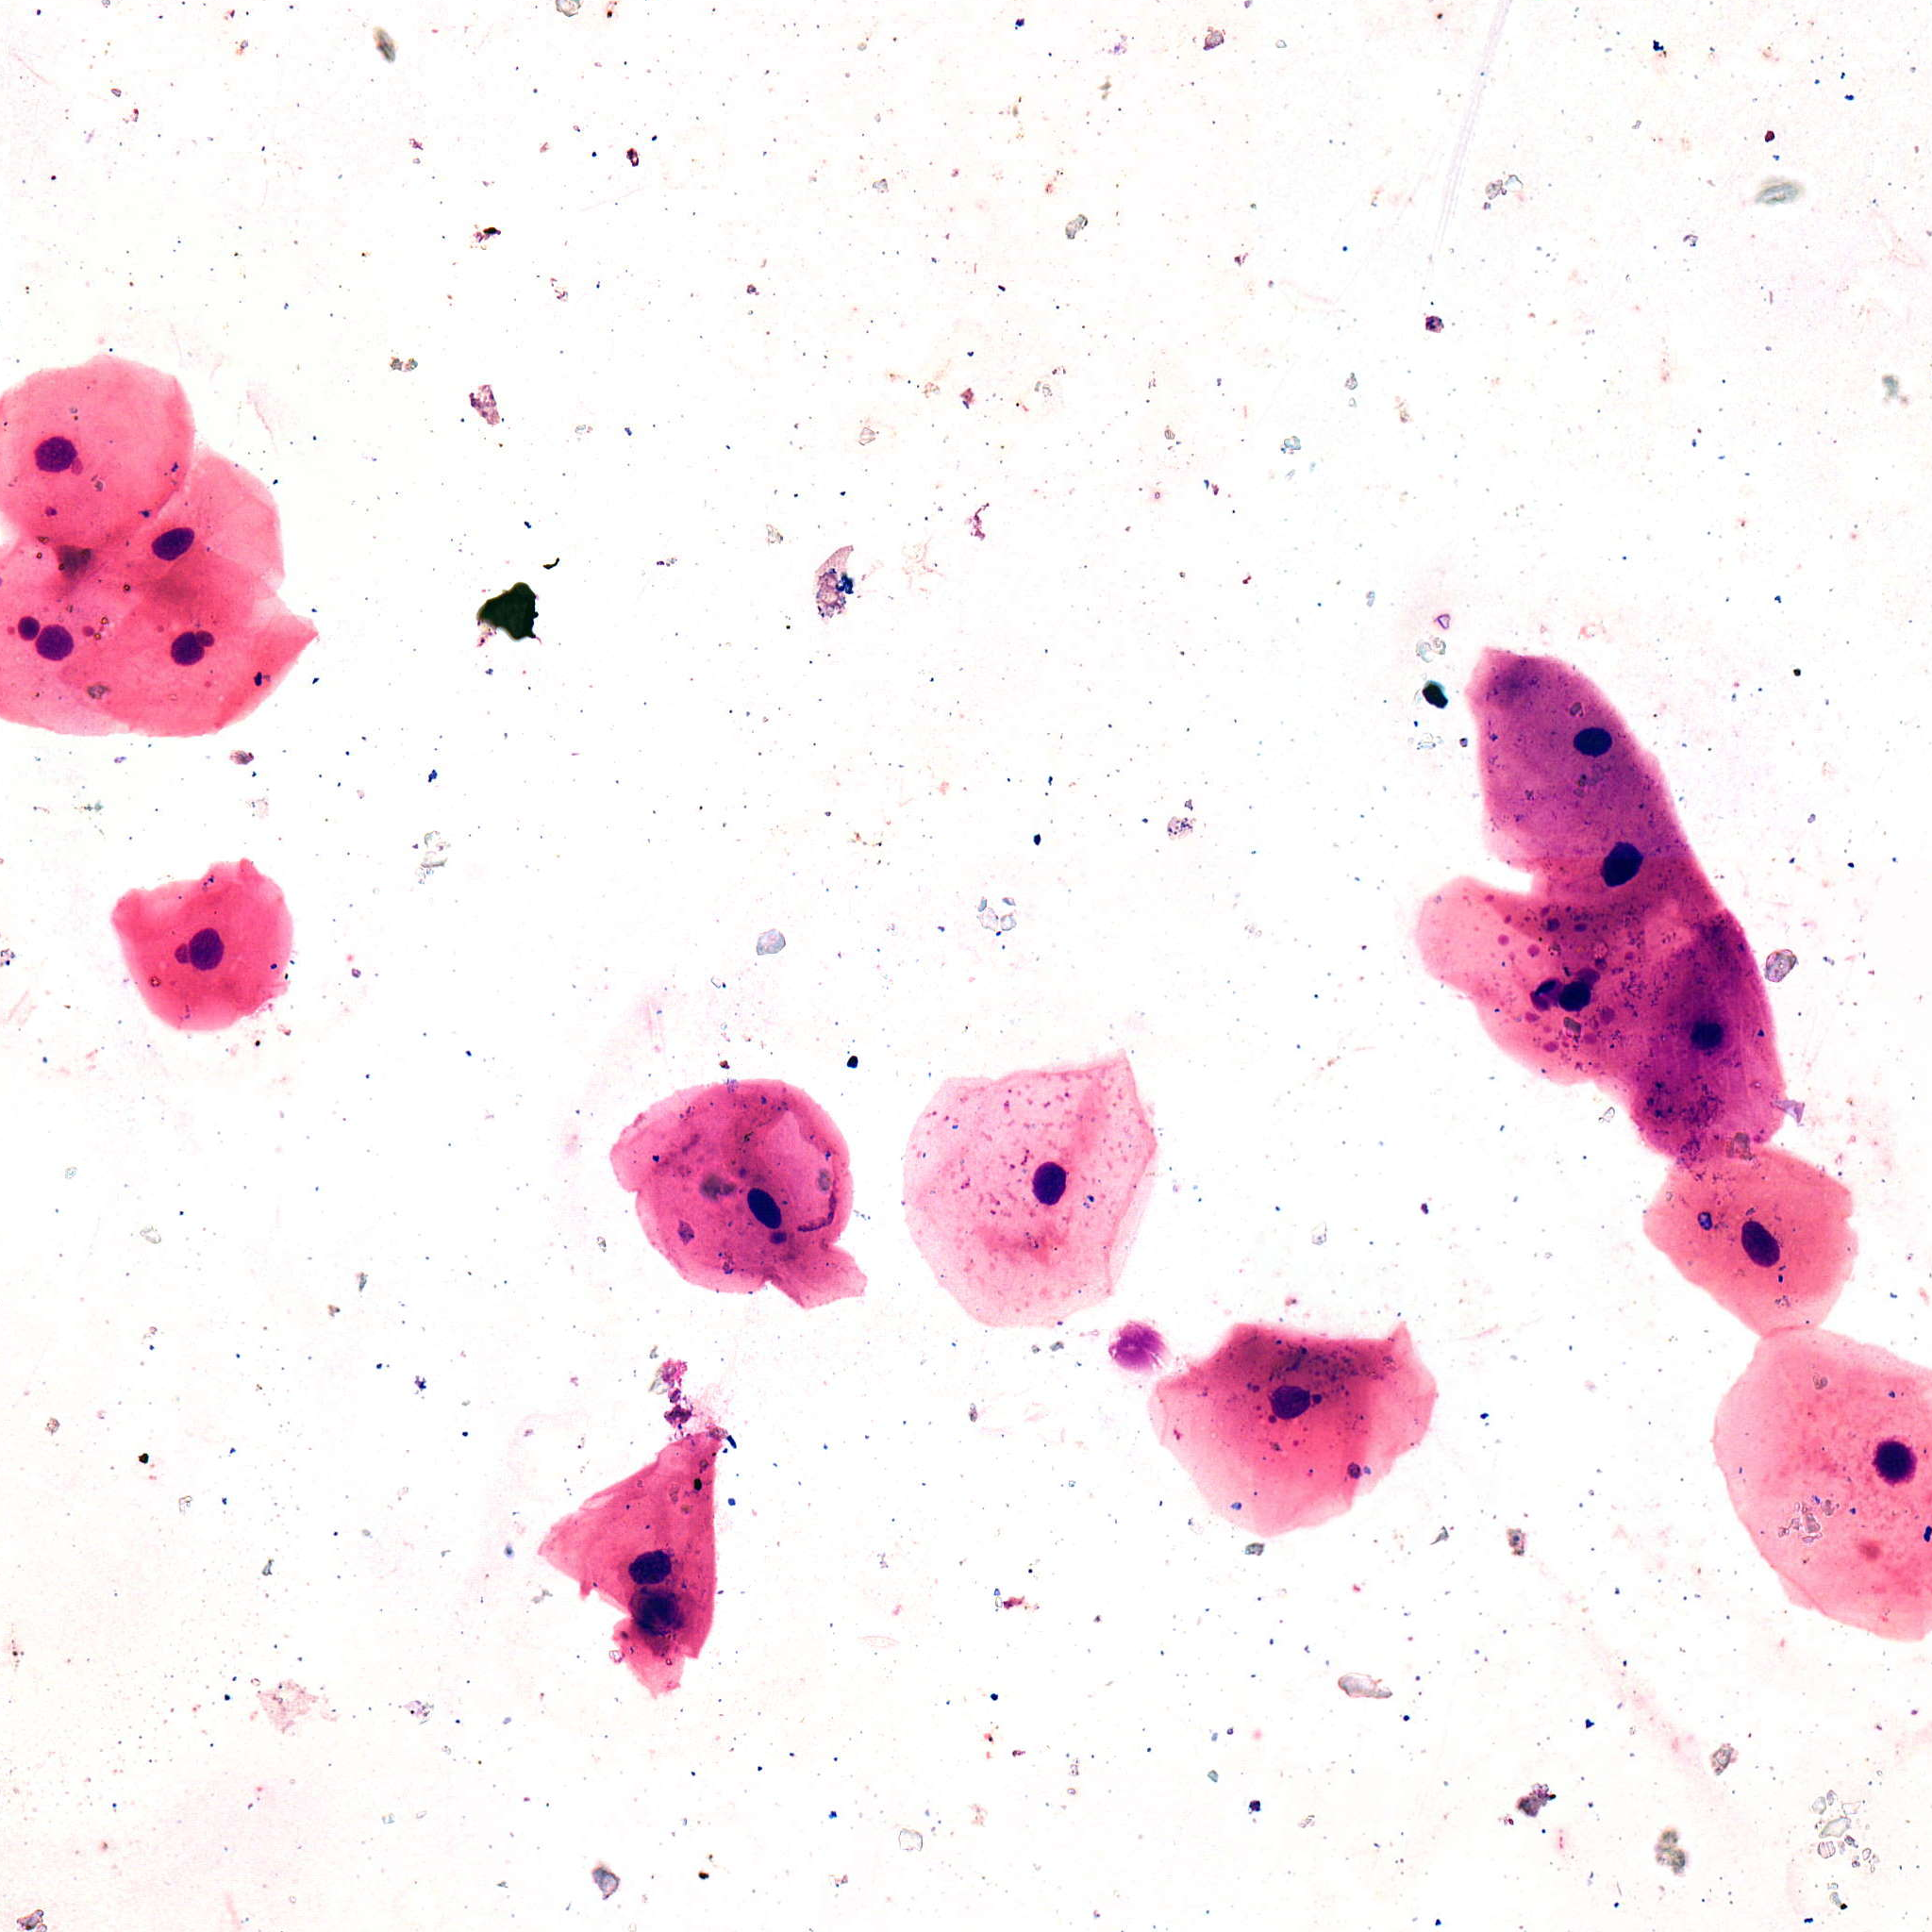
Oral exfoliative cytology (brush sample), MGG stain.
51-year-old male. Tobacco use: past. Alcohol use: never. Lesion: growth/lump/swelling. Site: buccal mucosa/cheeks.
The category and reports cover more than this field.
The sample was graded category I on a scale from I to IV: benign squamous cells without atypia.
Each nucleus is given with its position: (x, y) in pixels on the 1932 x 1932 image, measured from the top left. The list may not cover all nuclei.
Nuclei: (55, 454); (174, 543); (54, 641); (188, 649); (1592, 742); (1621, 864); (205, 949); (1574, 997); (1707, 1035); (1049, 1183); (764, 1208); (1760, 1244); (1290, 1401); (1894, 1461); (649, 1566)
Original report on the patient: Normal.
Later read of this slide: Normal.